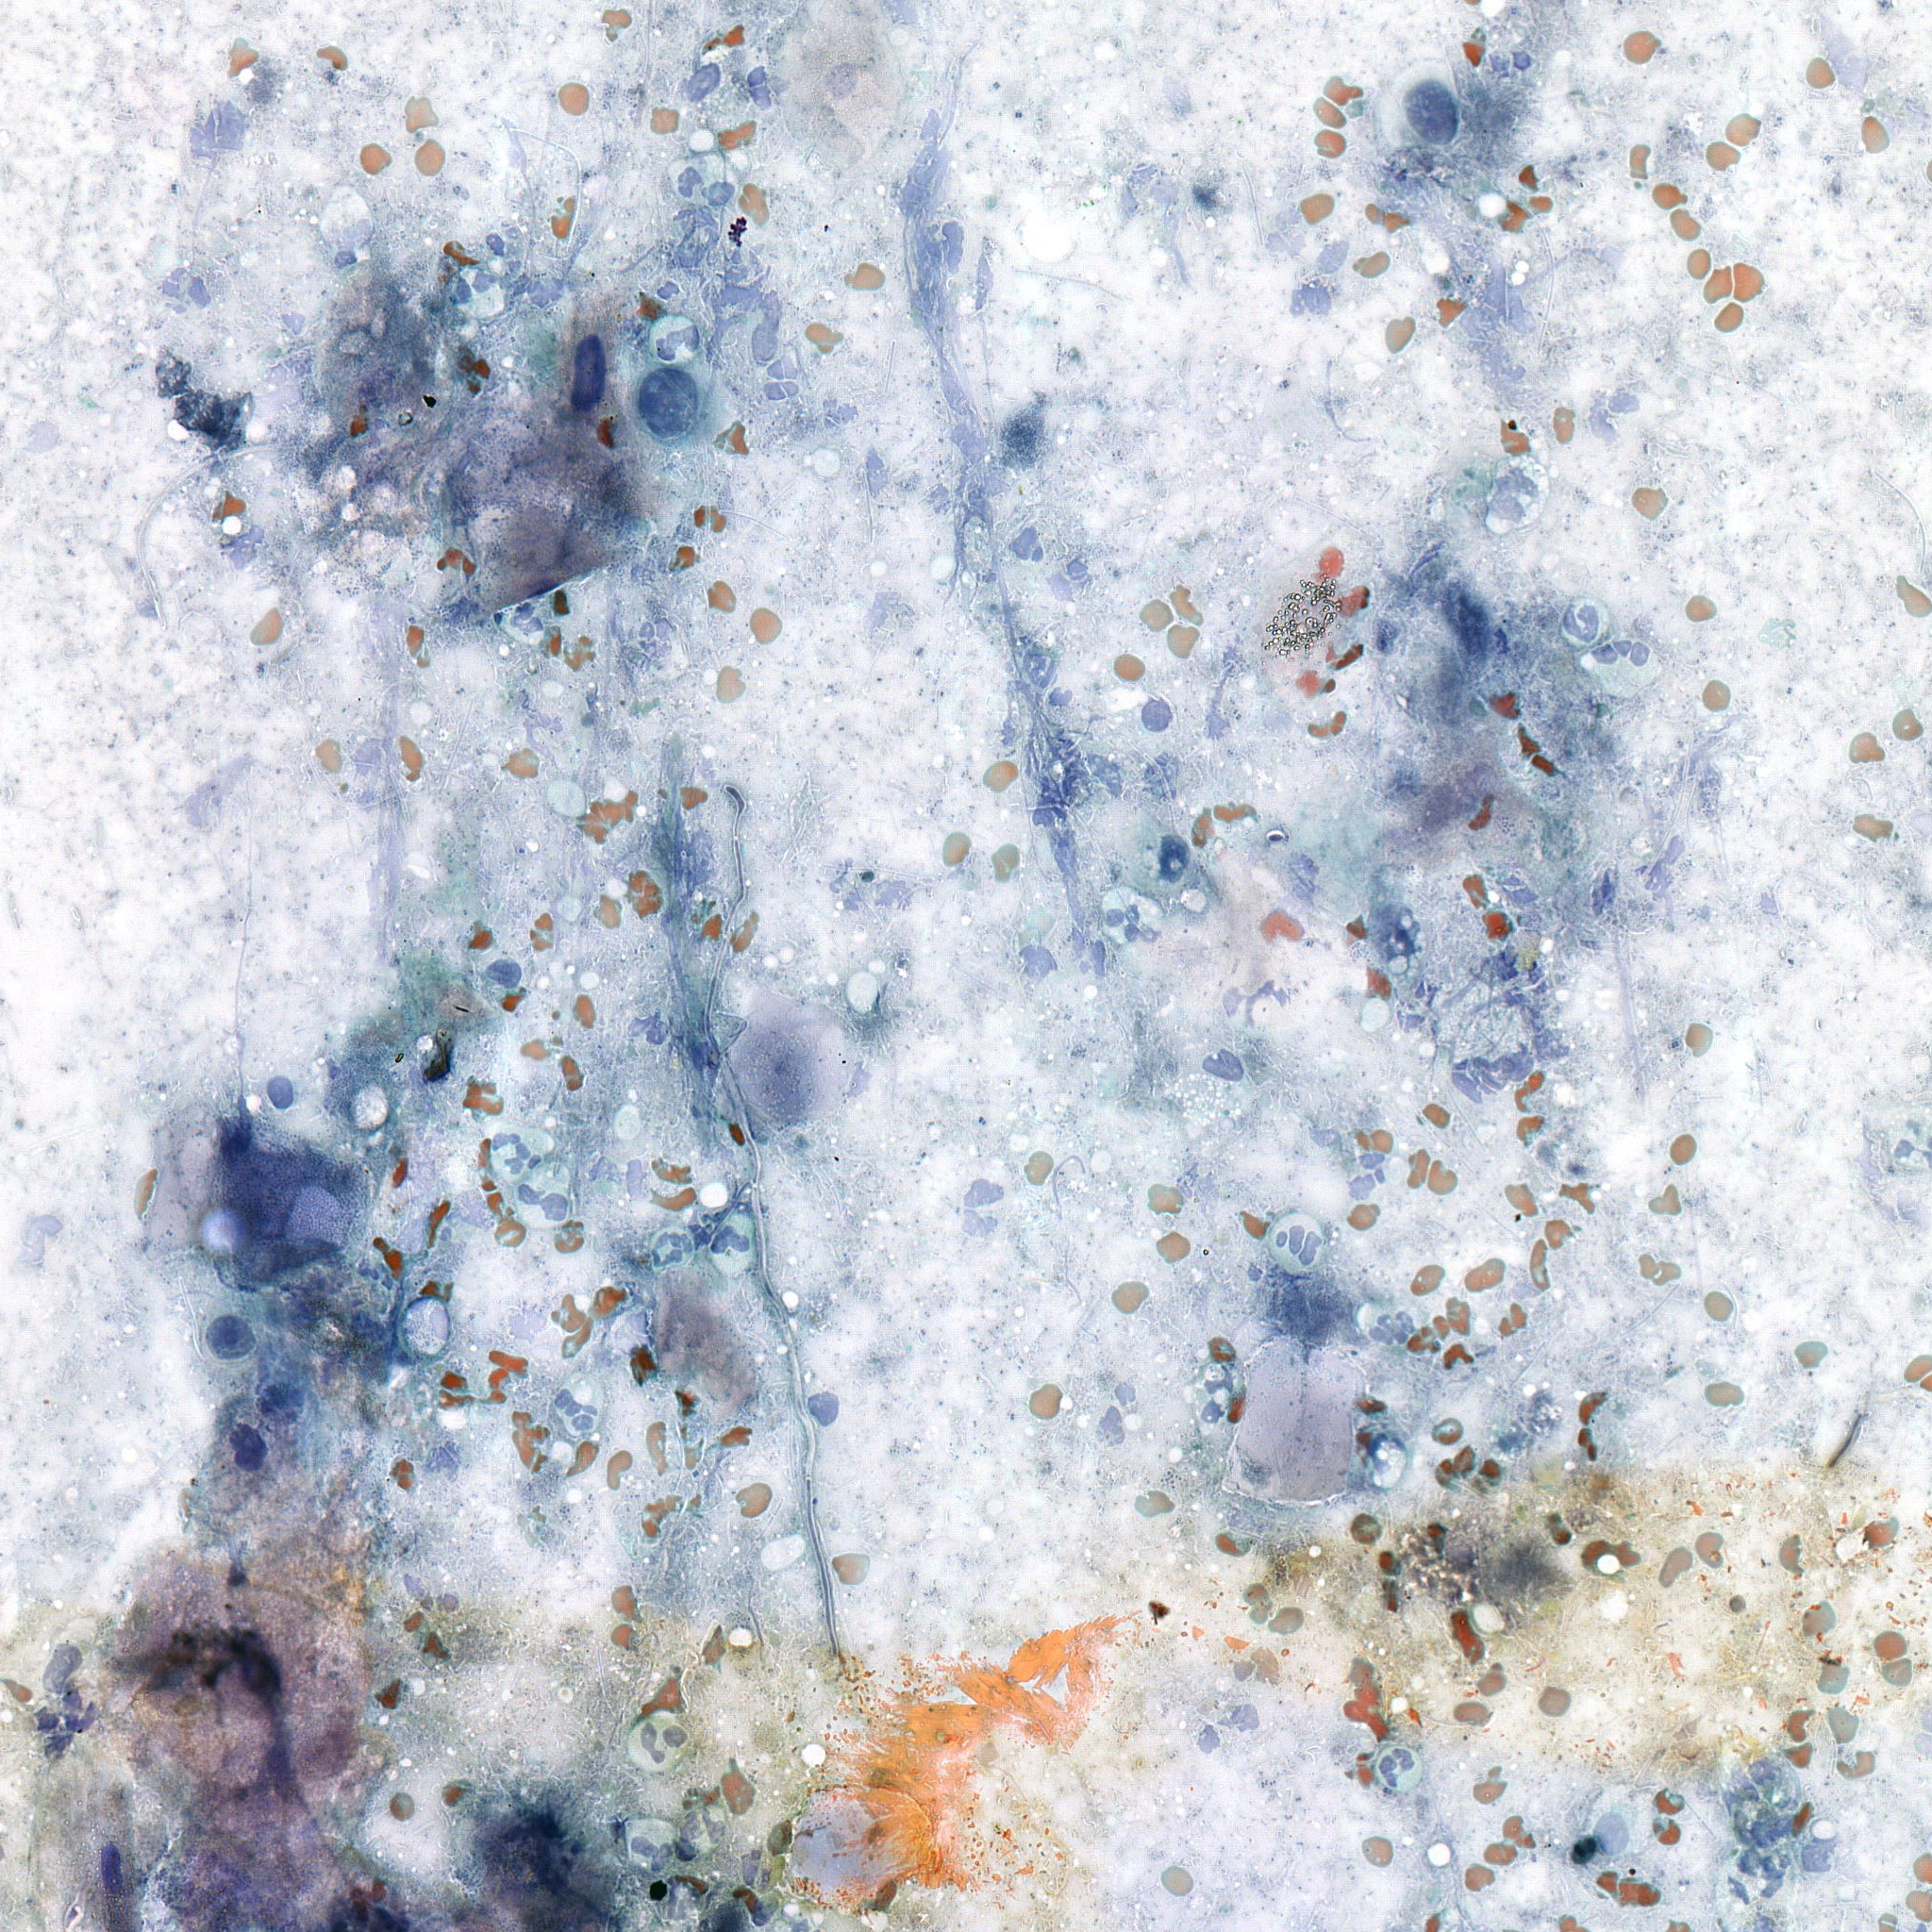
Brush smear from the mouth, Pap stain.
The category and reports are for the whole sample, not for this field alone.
Sample category II or III (scale I to IV): mild changes up to atypical or suspicious cells, not definitely malignant.
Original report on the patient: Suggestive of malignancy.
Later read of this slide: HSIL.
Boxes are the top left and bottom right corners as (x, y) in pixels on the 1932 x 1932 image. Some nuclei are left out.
1. Nucleus: (202, 1314), (256, 1360)